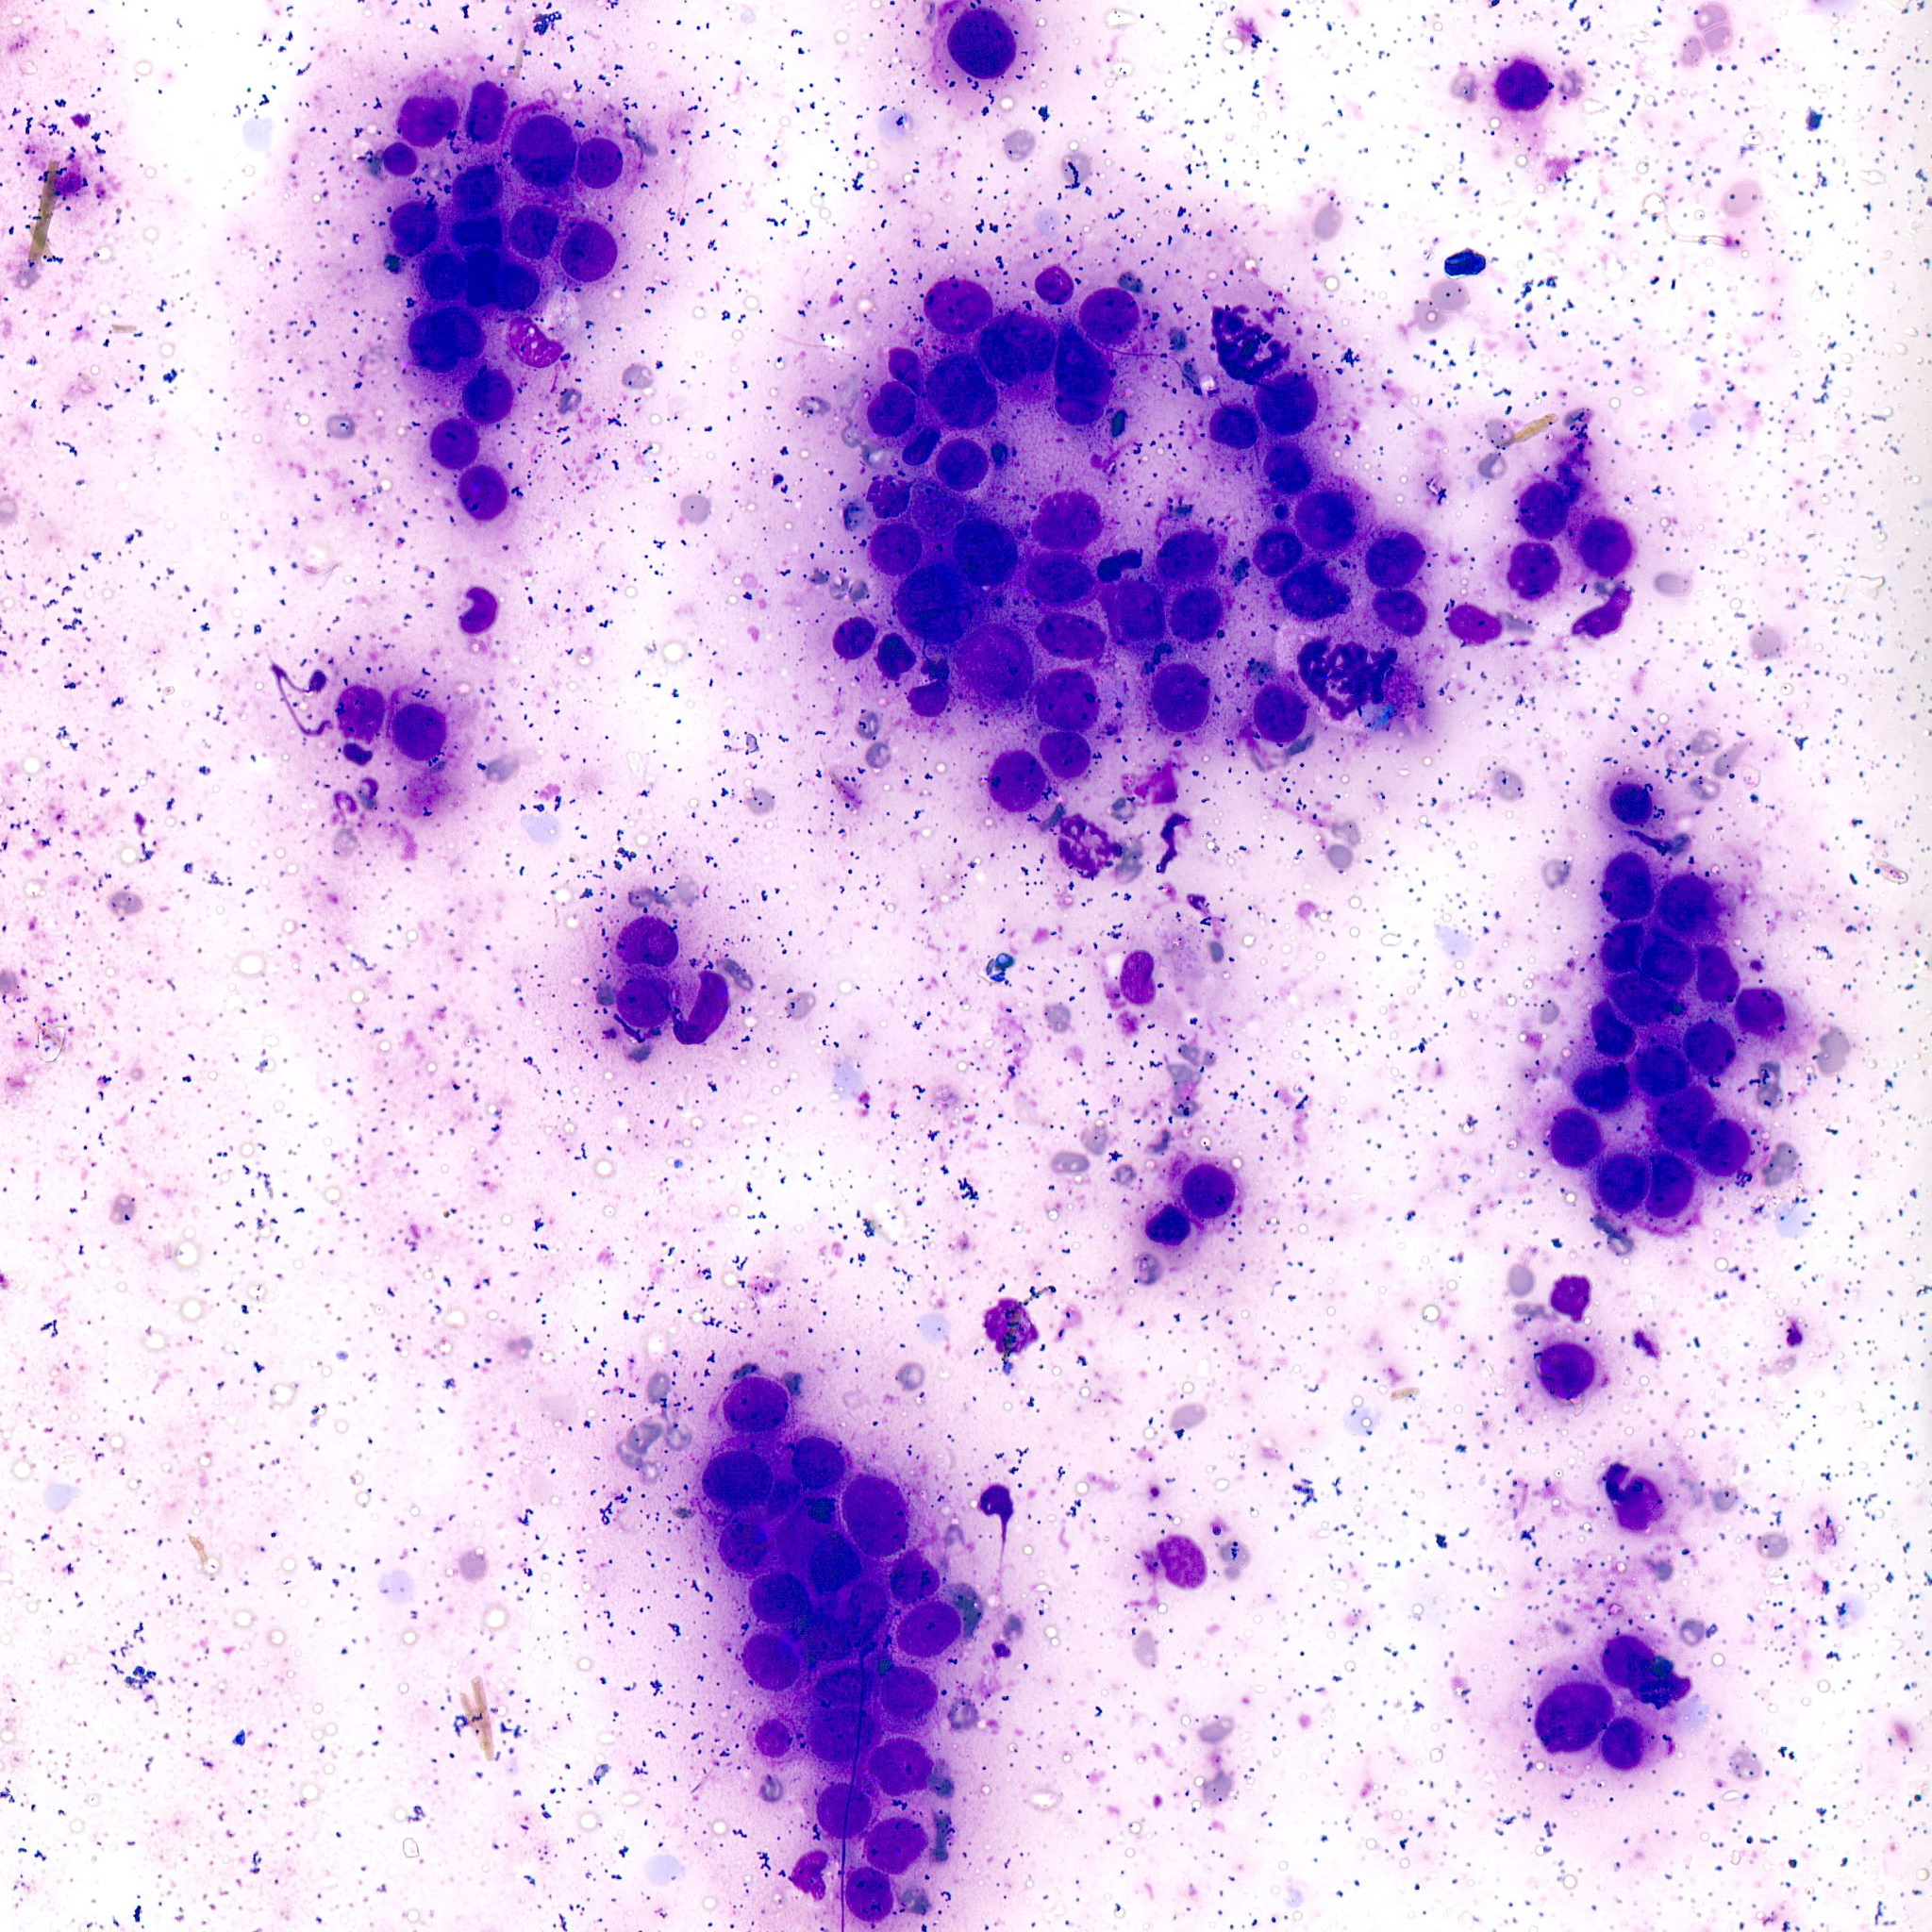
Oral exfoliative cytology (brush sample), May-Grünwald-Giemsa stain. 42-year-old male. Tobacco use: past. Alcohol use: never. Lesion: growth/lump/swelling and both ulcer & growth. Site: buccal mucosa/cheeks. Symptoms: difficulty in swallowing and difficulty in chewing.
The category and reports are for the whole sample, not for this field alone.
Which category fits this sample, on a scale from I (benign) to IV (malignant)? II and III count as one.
Category IV: malignant cells with marked atypia.
First report, for the patient: Cancer.
Second report, for this slide: SCC.
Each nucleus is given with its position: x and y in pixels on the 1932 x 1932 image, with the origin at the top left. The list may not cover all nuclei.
Nuclei: x=981, y=43; x=542, y=151; x=600, y=163; x=478, y=188; x=415, y=230; x=533, y=232; x=588, y=251; x=444, y=275; x=518, y=287; x=1109, y=315; x=459, y=333; x=1018, y=348; x=963, y=391; x=486, y=397; x=1288, y=404; x=891, y=409; x=1233, y=426; x=455, y=444; x=963, y=465; x=1289, y=468; x=483, y=493; x=1068, y=521; x=1324, y=522; x=894, y=549; x=984, y=550; x=1188, y=555; x=1396, y=560; x=1059, y=579; x=932, y=603; x=1136, y=611; x=1195, y=615; x=995, y=664; x=1181, y=699; x=1066, y=699; x=360, y=714; x=1280, y=715; x=419, y=733; x=1632, y=804; x=1629, y=885; x=1668, y=958; x=1645, y=999; x=1711, y=1049; x=1665, y=1068; x=1602, y=1088; x=1685, y=1118; x=1574, y=1138; x=1724, y=1147; x=1622, y=1181; x=1669, y=1186; x=819, y=1463; x=736, y=1479; x=877, y=1516; x=833, y=1562; x=779, y=1598; x=929, y=1628; x=827, y=1638; x=771, y=1661; x=843, y=1686; x=907, y=1693; x=1575, y=1718; x=832, y=1738; x=900, y=1767; x=844, y=1811; x=897, y=1846; x=869, y=1894